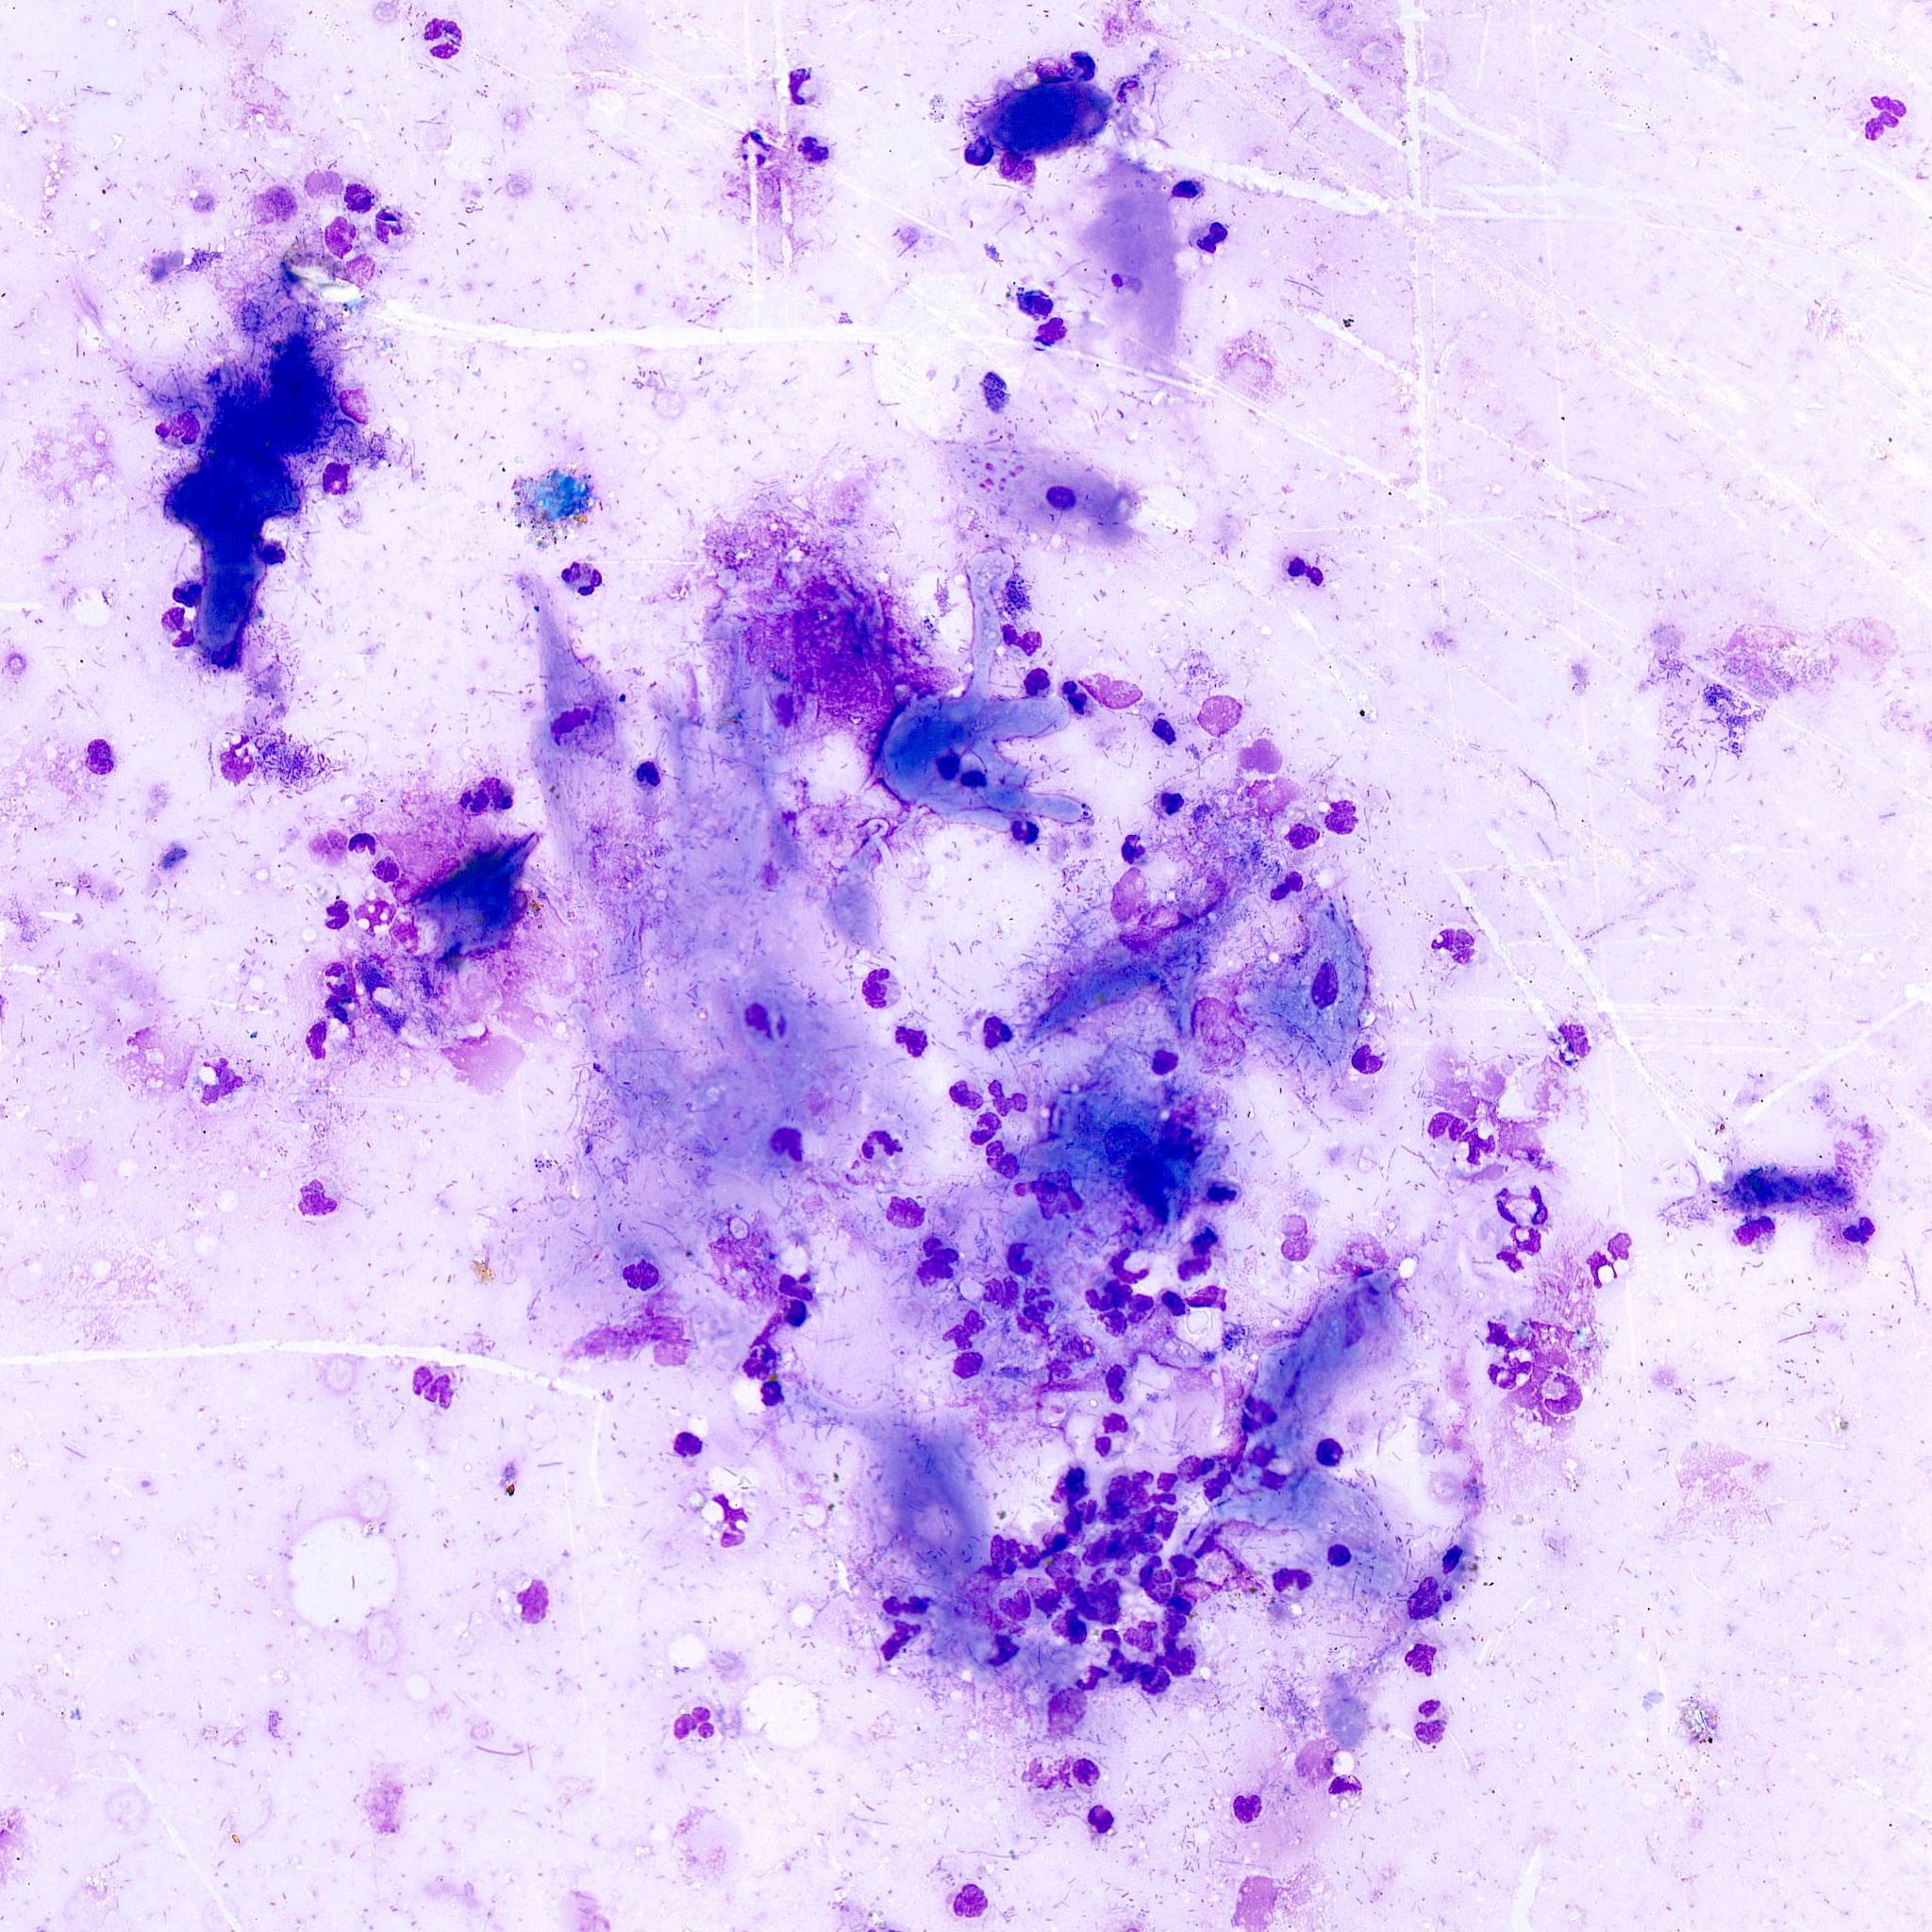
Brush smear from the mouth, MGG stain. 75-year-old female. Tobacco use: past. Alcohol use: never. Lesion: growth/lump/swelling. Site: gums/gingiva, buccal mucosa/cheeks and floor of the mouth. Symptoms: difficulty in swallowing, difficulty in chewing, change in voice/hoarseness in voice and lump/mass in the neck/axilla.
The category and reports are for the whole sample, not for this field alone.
Sample category IV (scale I to IV): malignant cells.
Original report on the patient: Squamous cell carcinoma.
Later read of this slide: SCC.
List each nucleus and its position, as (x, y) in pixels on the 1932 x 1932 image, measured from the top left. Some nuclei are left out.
Nuclei: (1061, 498); (947, 766); (1324, 984); (757, 1019); (1128, 1143); (786, 1144); (1339, 1556)